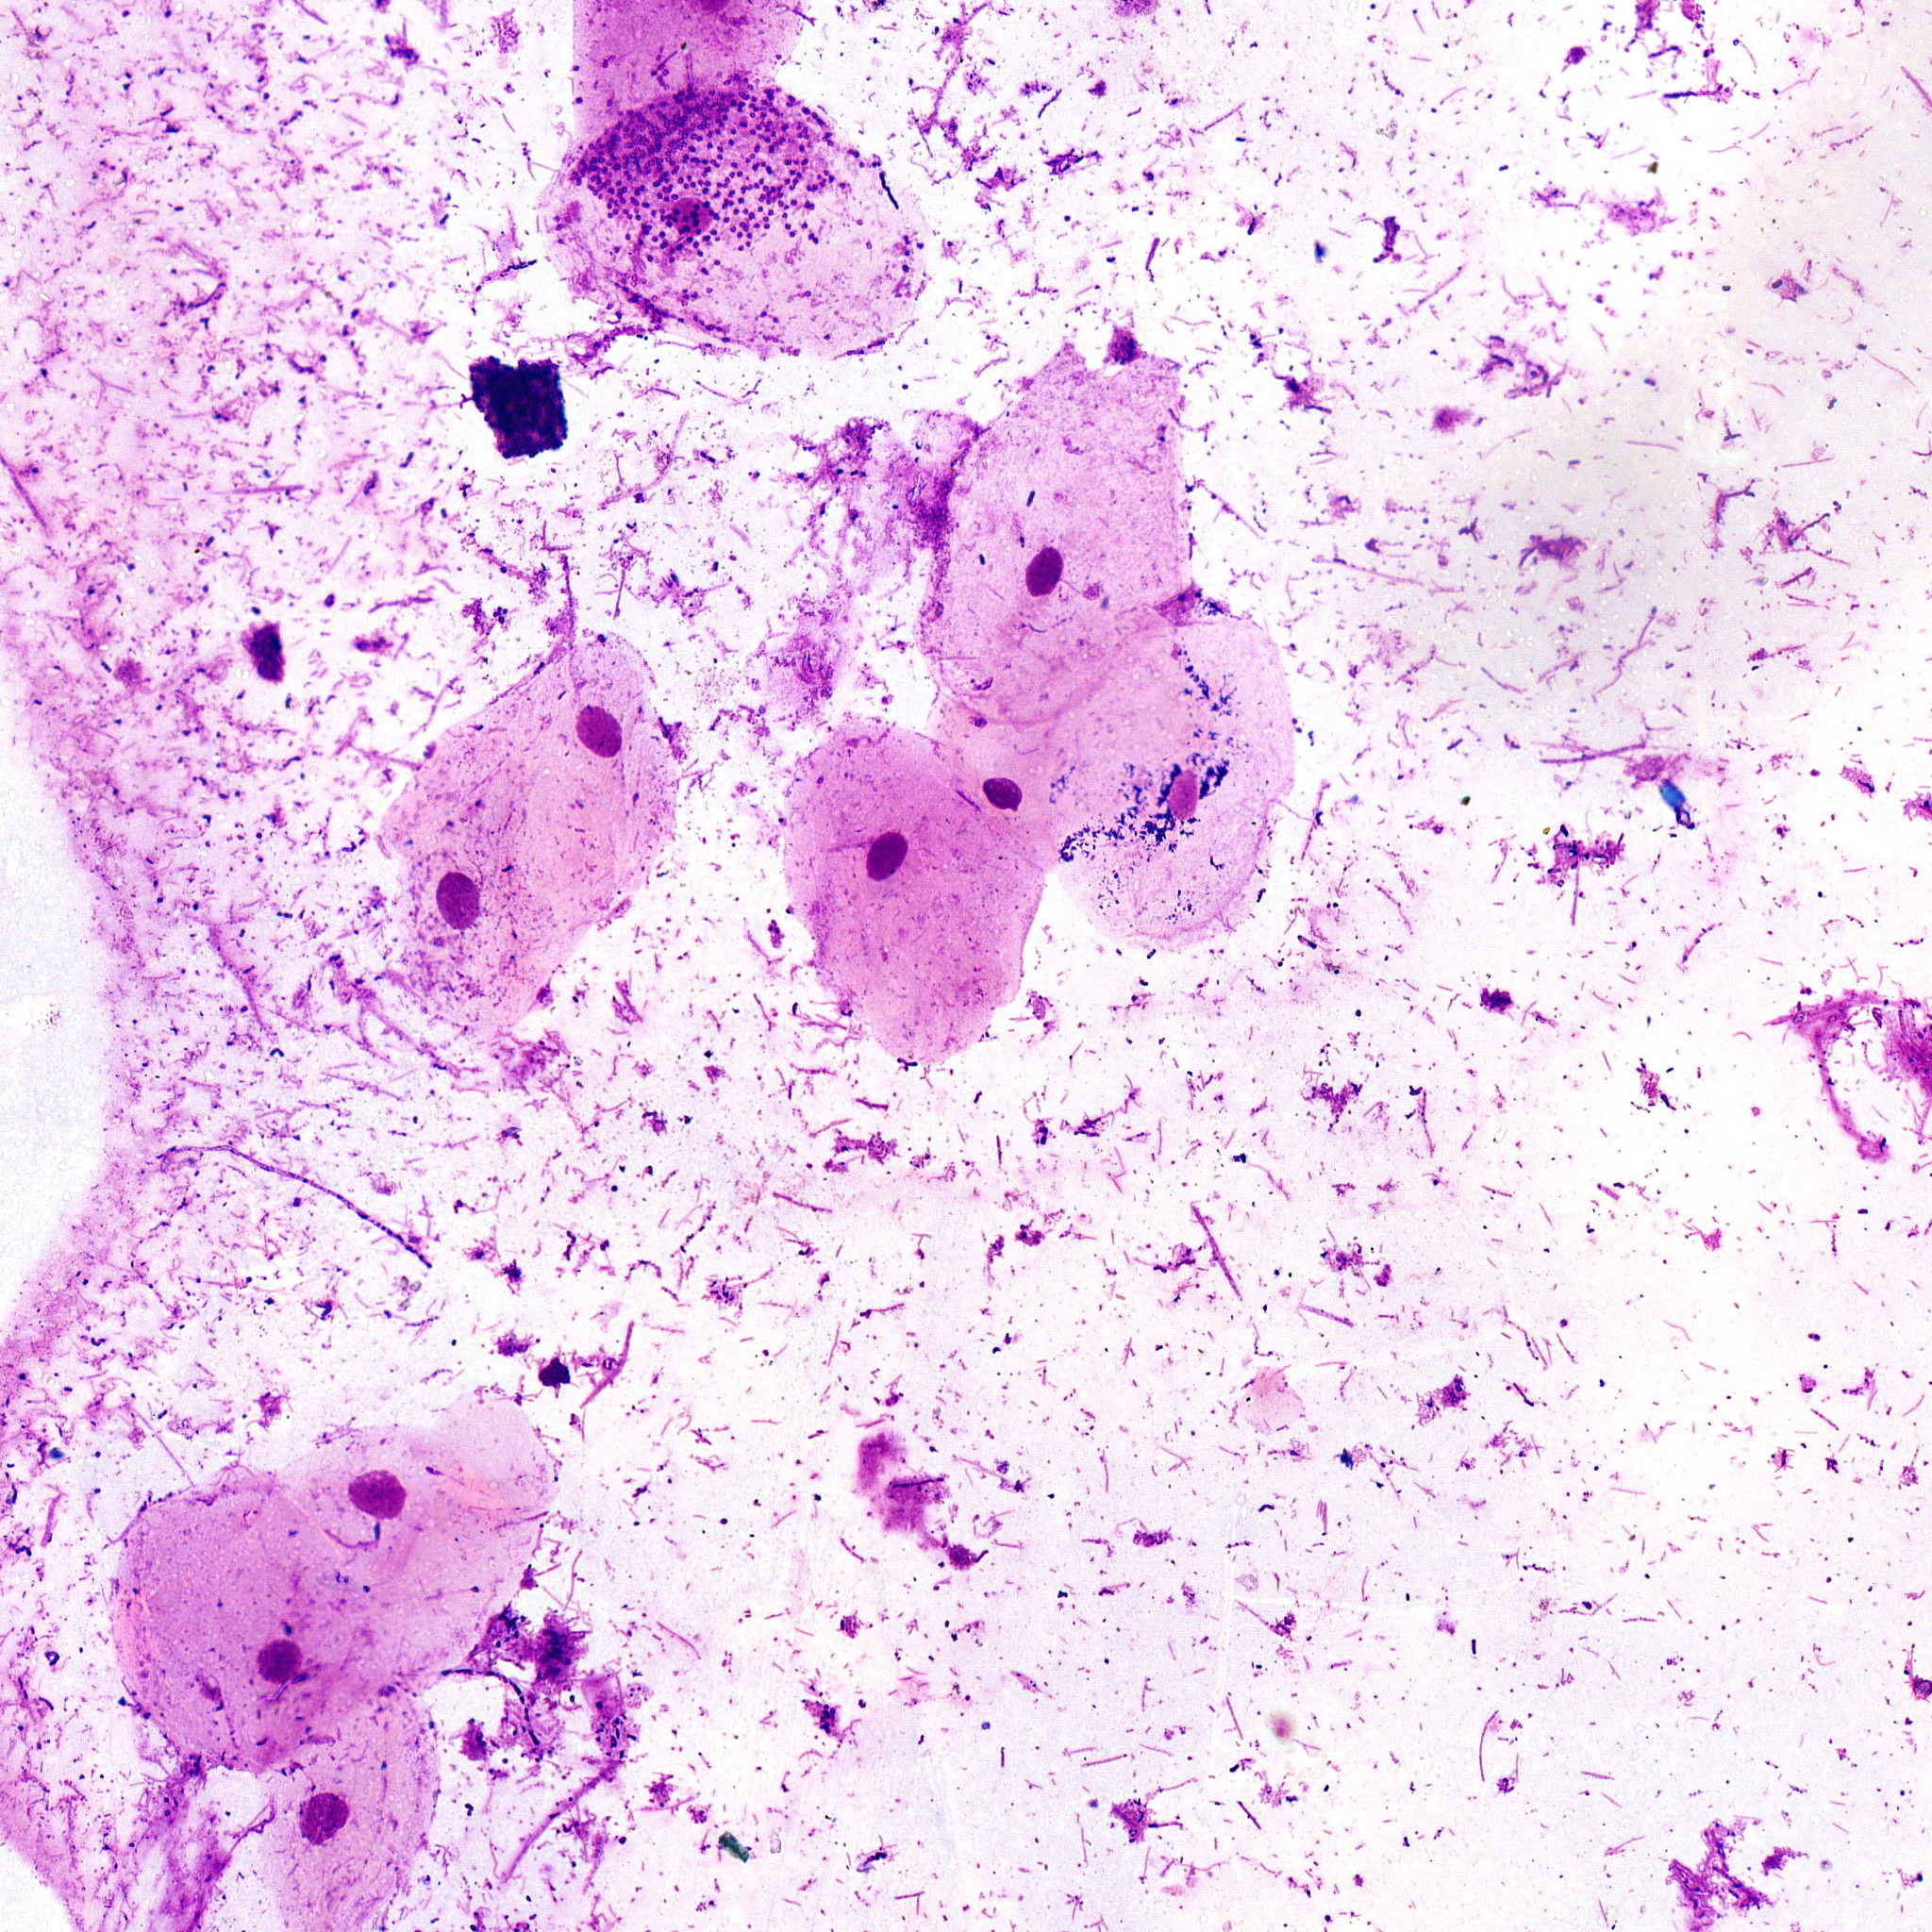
Brush smear from the mouth, May-Grünwald-Giemsa stain.
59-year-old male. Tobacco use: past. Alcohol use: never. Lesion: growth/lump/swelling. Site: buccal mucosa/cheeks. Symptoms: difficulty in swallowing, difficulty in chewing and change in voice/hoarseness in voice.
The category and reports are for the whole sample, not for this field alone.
Sample category II or III (scale I to IV): changes from mild to suspicious, short of a definite malignant diagnosis.
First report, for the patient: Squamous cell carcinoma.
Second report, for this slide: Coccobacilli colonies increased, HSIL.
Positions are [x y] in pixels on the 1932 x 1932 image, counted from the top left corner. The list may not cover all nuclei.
Nuclei: [691 217]; [1044 571]; [599 732]; [1001 794]; [1184 795]; [887 856]; [457 900]; [376 1494]; [279 1659]; [322 1817]